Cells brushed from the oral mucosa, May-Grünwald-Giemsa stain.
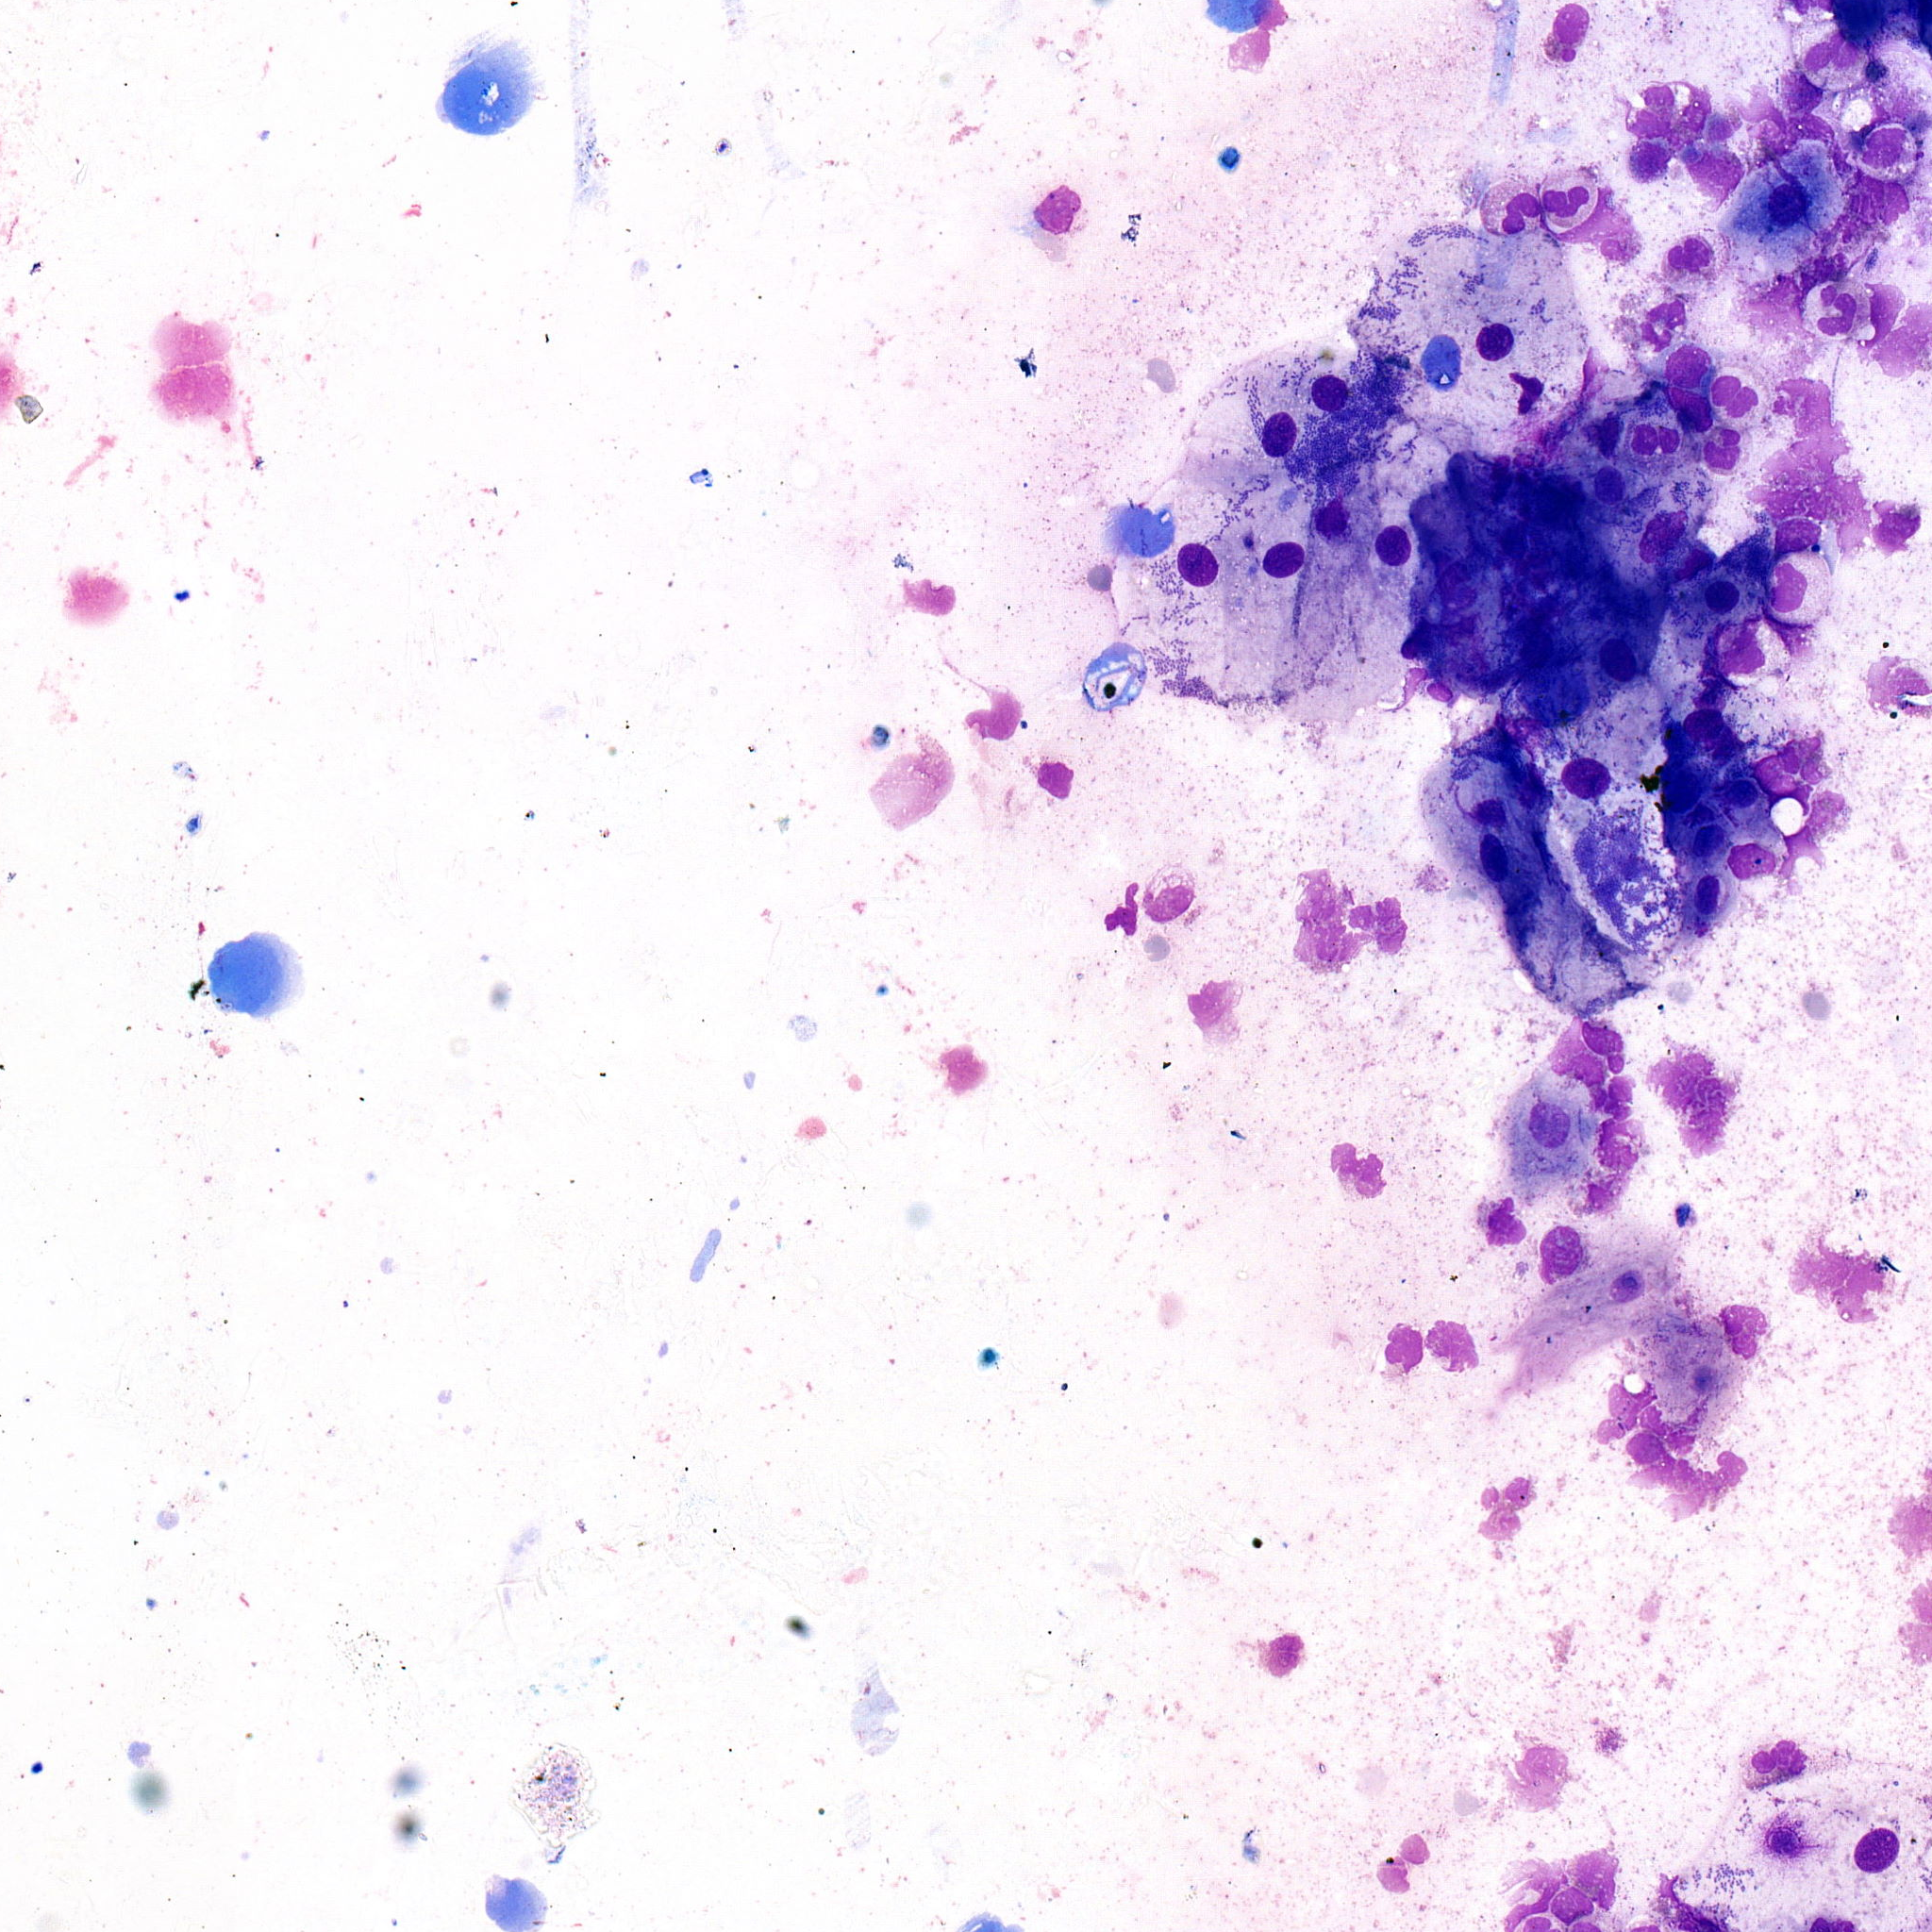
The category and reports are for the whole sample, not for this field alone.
The sample was graded category II or III on a scale from I to IV: mild changes up to atypical or suspicious cells, not definitely malignant.
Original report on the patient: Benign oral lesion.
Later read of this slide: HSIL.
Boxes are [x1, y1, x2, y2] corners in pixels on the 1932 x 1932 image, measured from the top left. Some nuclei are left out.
Nuclei: [1769, 179, 1811, 229]; [1475, 324, 1513, 360]; [1311, 375, 1348, 410]; [1261, 411, 1296, 457]; [1594, 466, 1624, 503]; [1315, 497, 1347, 540]; [1375, 525, 1409, 565]; [1262, 541, 1304, 577]; [1177, 542, 1218, 586]; [1704, 581, 1739, 613]; [1598, 638, 1636, 681]; [1686, 708, 1724, 741]; [1664, 771, 1700, 812]; [1727, 778, 1757, 806]; [1691, 824, 1724, 856]; [1482, 835, 1507, 882]; [1694, 874, 1719, 916]